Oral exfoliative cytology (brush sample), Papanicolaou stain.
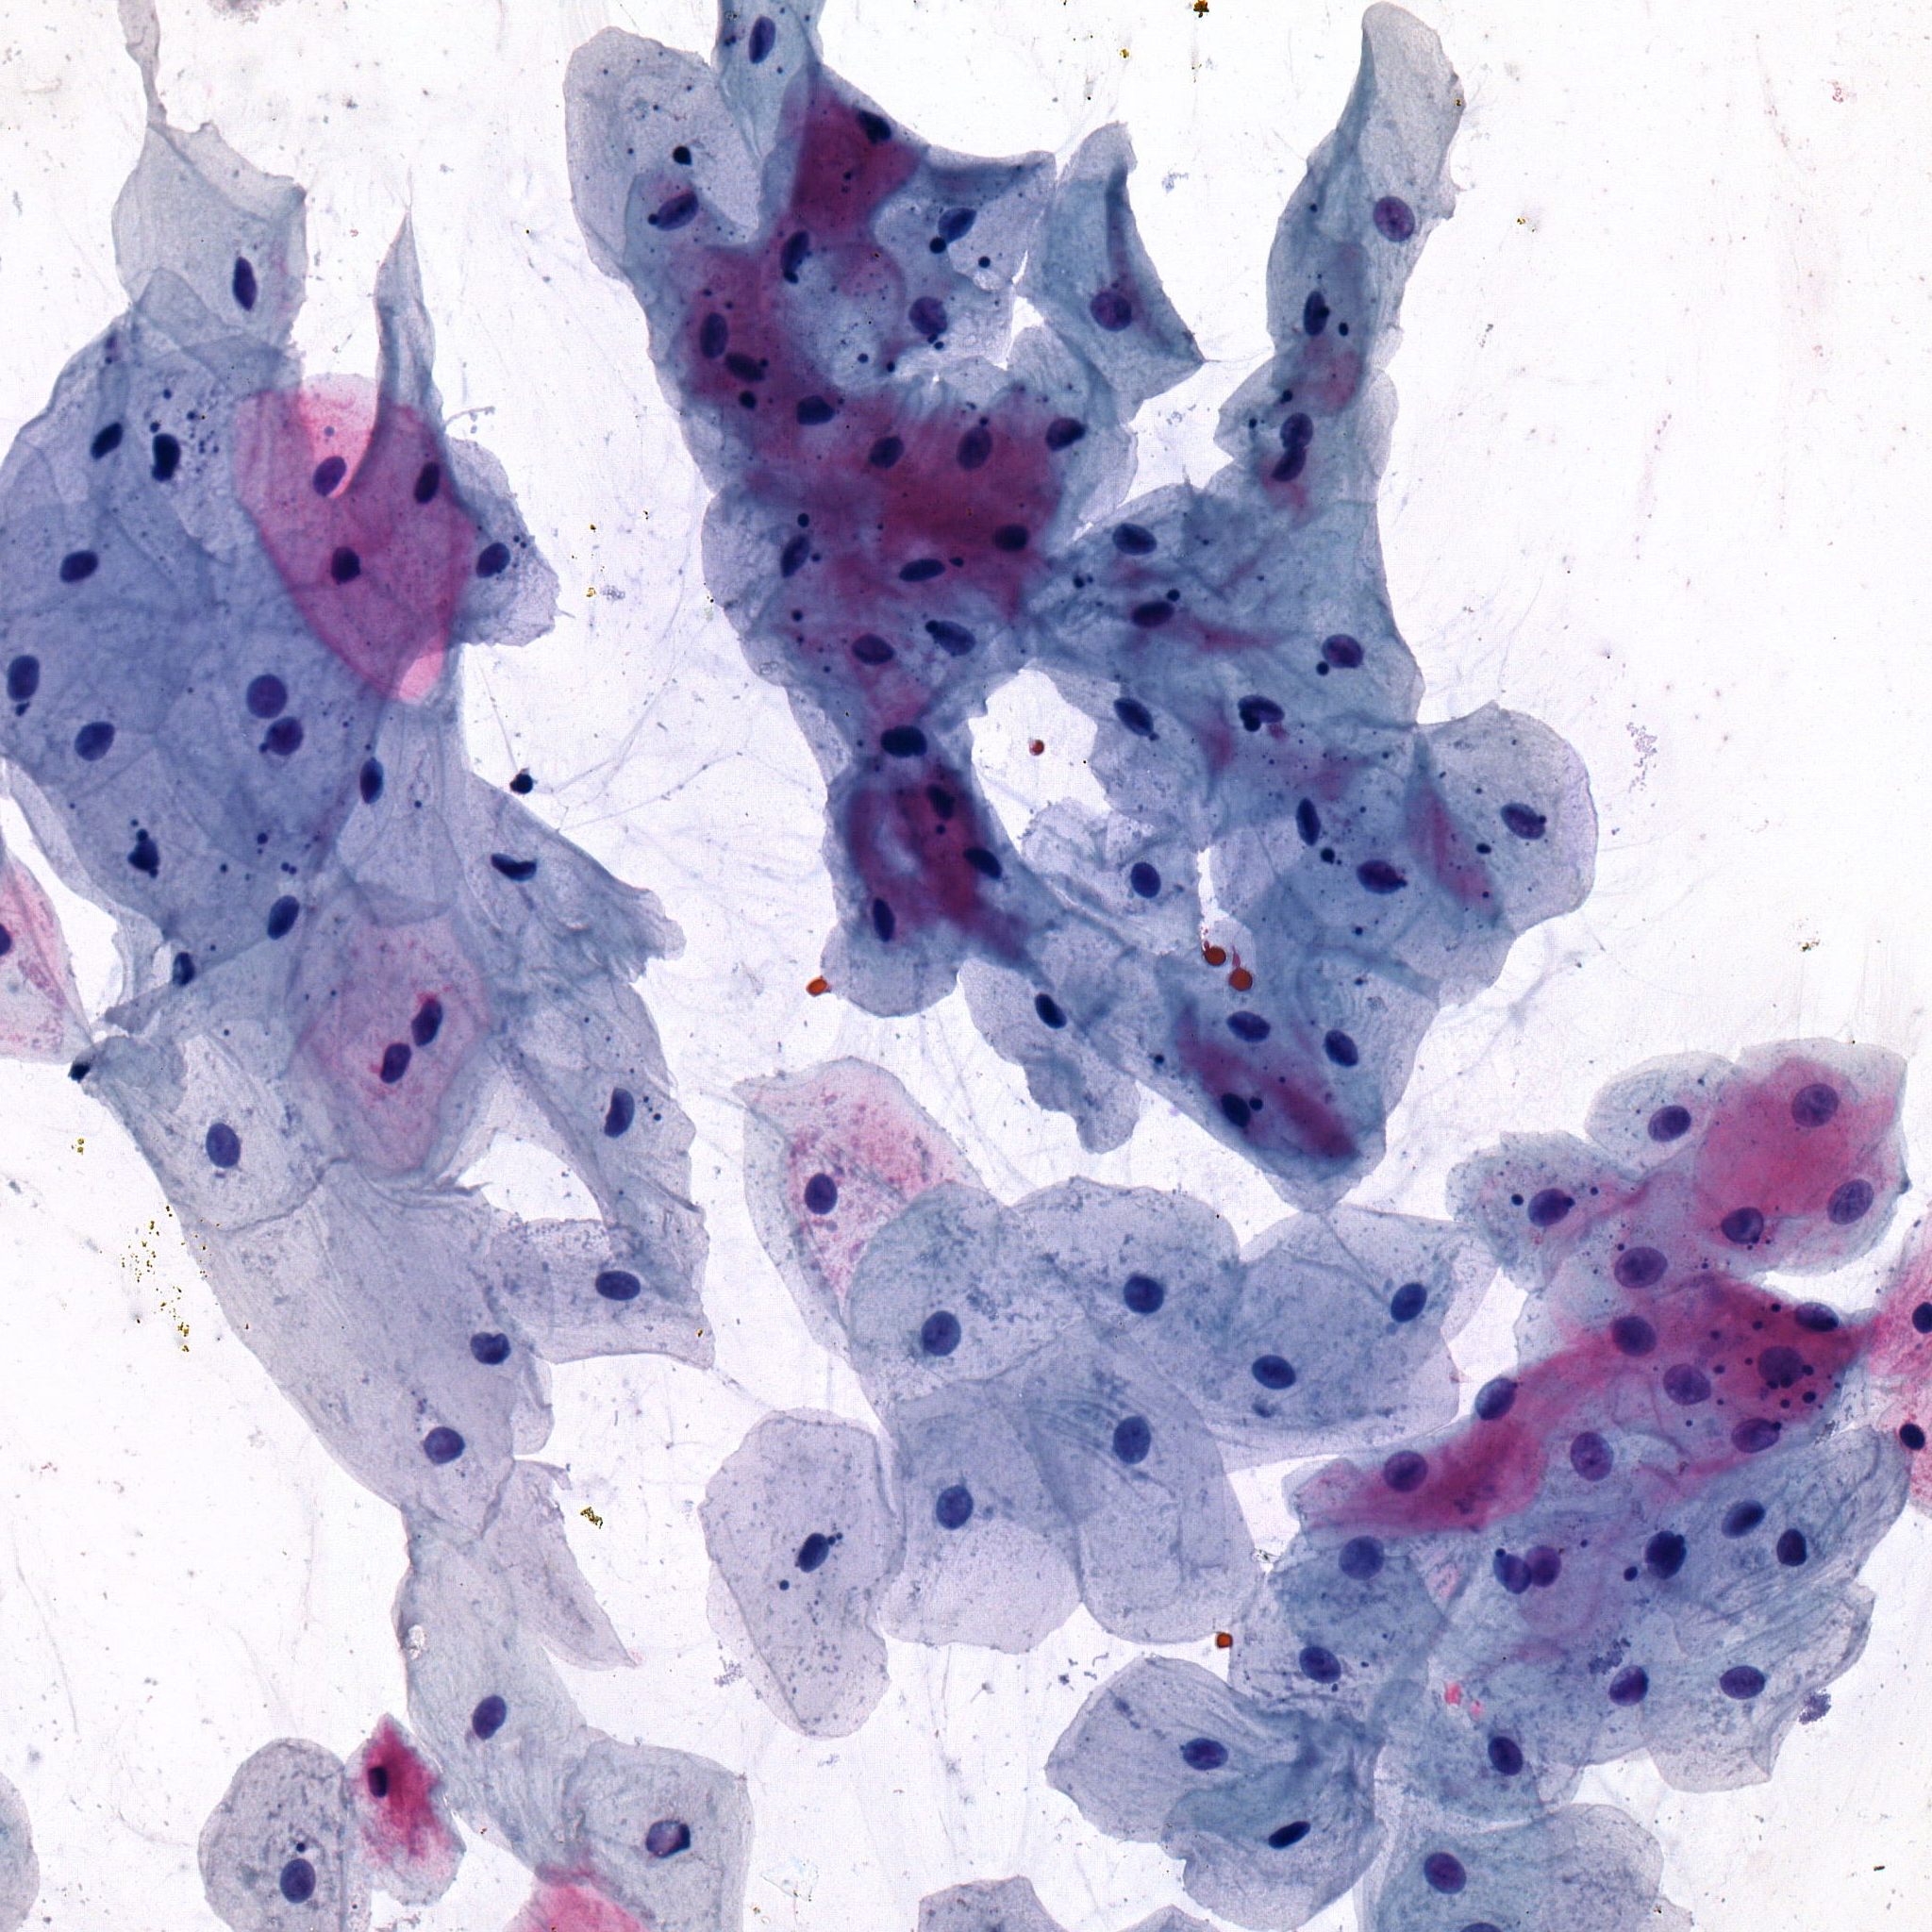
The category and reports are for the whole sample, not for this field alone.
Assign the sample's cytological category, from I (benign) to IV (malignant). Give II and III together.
Category I: benign squamous cells without atypia.
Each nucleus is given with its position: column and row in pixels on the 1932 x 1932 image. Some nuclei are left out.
Nuclei: column 762, row 40; column 875, row 126; column 673, row 209; column 1394, row 219; column 958, row 224; column 794, row 251; column 244, row 283; column 1111, row 308; column 1317, row 313; column 928, row 319; column 714, row 335; column 746, row 367; column 816, row 410; column 1297, row 431; column 1066, row 433; column 107, row 440; column 974, row 446; column 886, row 452; column 166, row 458; column 1290, row 465; column 329, row 475; column 427, row 482; column 1011, row 538; column 1134, row 538; column 795, row 556; column 492, row 559; column 346, row 565; column 79, row 566; column 922, row 570; column 1152, row 613; column 954, row 639; column 873, row 650; column 1342, row 651; column 23, row 678; column 267, row 696; column 1261, row 708; column 1134, row 717; column 283, row 737; column 94, row 741; column 904, row 741; column 371, row 780; column 941, row 802; column 1308, row 822; column 1524, row 822; column 982, row 862; column 1381, row 877; column 1145, row 879; column 284, row 917; column 883, row 919; column 7, row 940; column 183, row 969; column 1050, row 1010; column 427, row 1021; column 1248, row 1026; column 1341, row 1048; column 395, row 1063; column 1815, row 1105; column 1235, row 1110; column 619, row 1112; column 1669, row 1123; column 223, row 1145; column 820, row 1194; column 1851, row 1201; column 1551, row 1207; column 1742, row 1226; column 1641, row 1267; column 618, row 1285; column 1144, row 1294; column 1408, row 1302; column 1817, row 1317; column 1921, row 1317; column 940, row 1334; column 1633, row 1335; column 491, row 1349; column 1780, row 1366; column 1274, row 1372; column 1686, row 1384; column 1497, row 1399; column 1756, row 1435; column 1911, row 1437; column 1131, row 1440; column 443, row 1445; column 1591, row 1456; column 1405, row 1471; column 954, row 1507; column 1743, row 1519; column 1791, row 1547; column 813, row 1552; column 1665, row 1554; column 1361, row 1557; column 1543, row 1566; column 1511, row 1574; column 1319, row 1664; column 1742, row 1682; column 1628, row 1686; column 489, row 1717; column 1204, row 1754; column 1506, row 1755; column 1289, row 1835; column 668, row 1839; column 1444, row 1873; column 297, row 1880
Original report on the patient: Normal.
Later read of this slide: NILM.